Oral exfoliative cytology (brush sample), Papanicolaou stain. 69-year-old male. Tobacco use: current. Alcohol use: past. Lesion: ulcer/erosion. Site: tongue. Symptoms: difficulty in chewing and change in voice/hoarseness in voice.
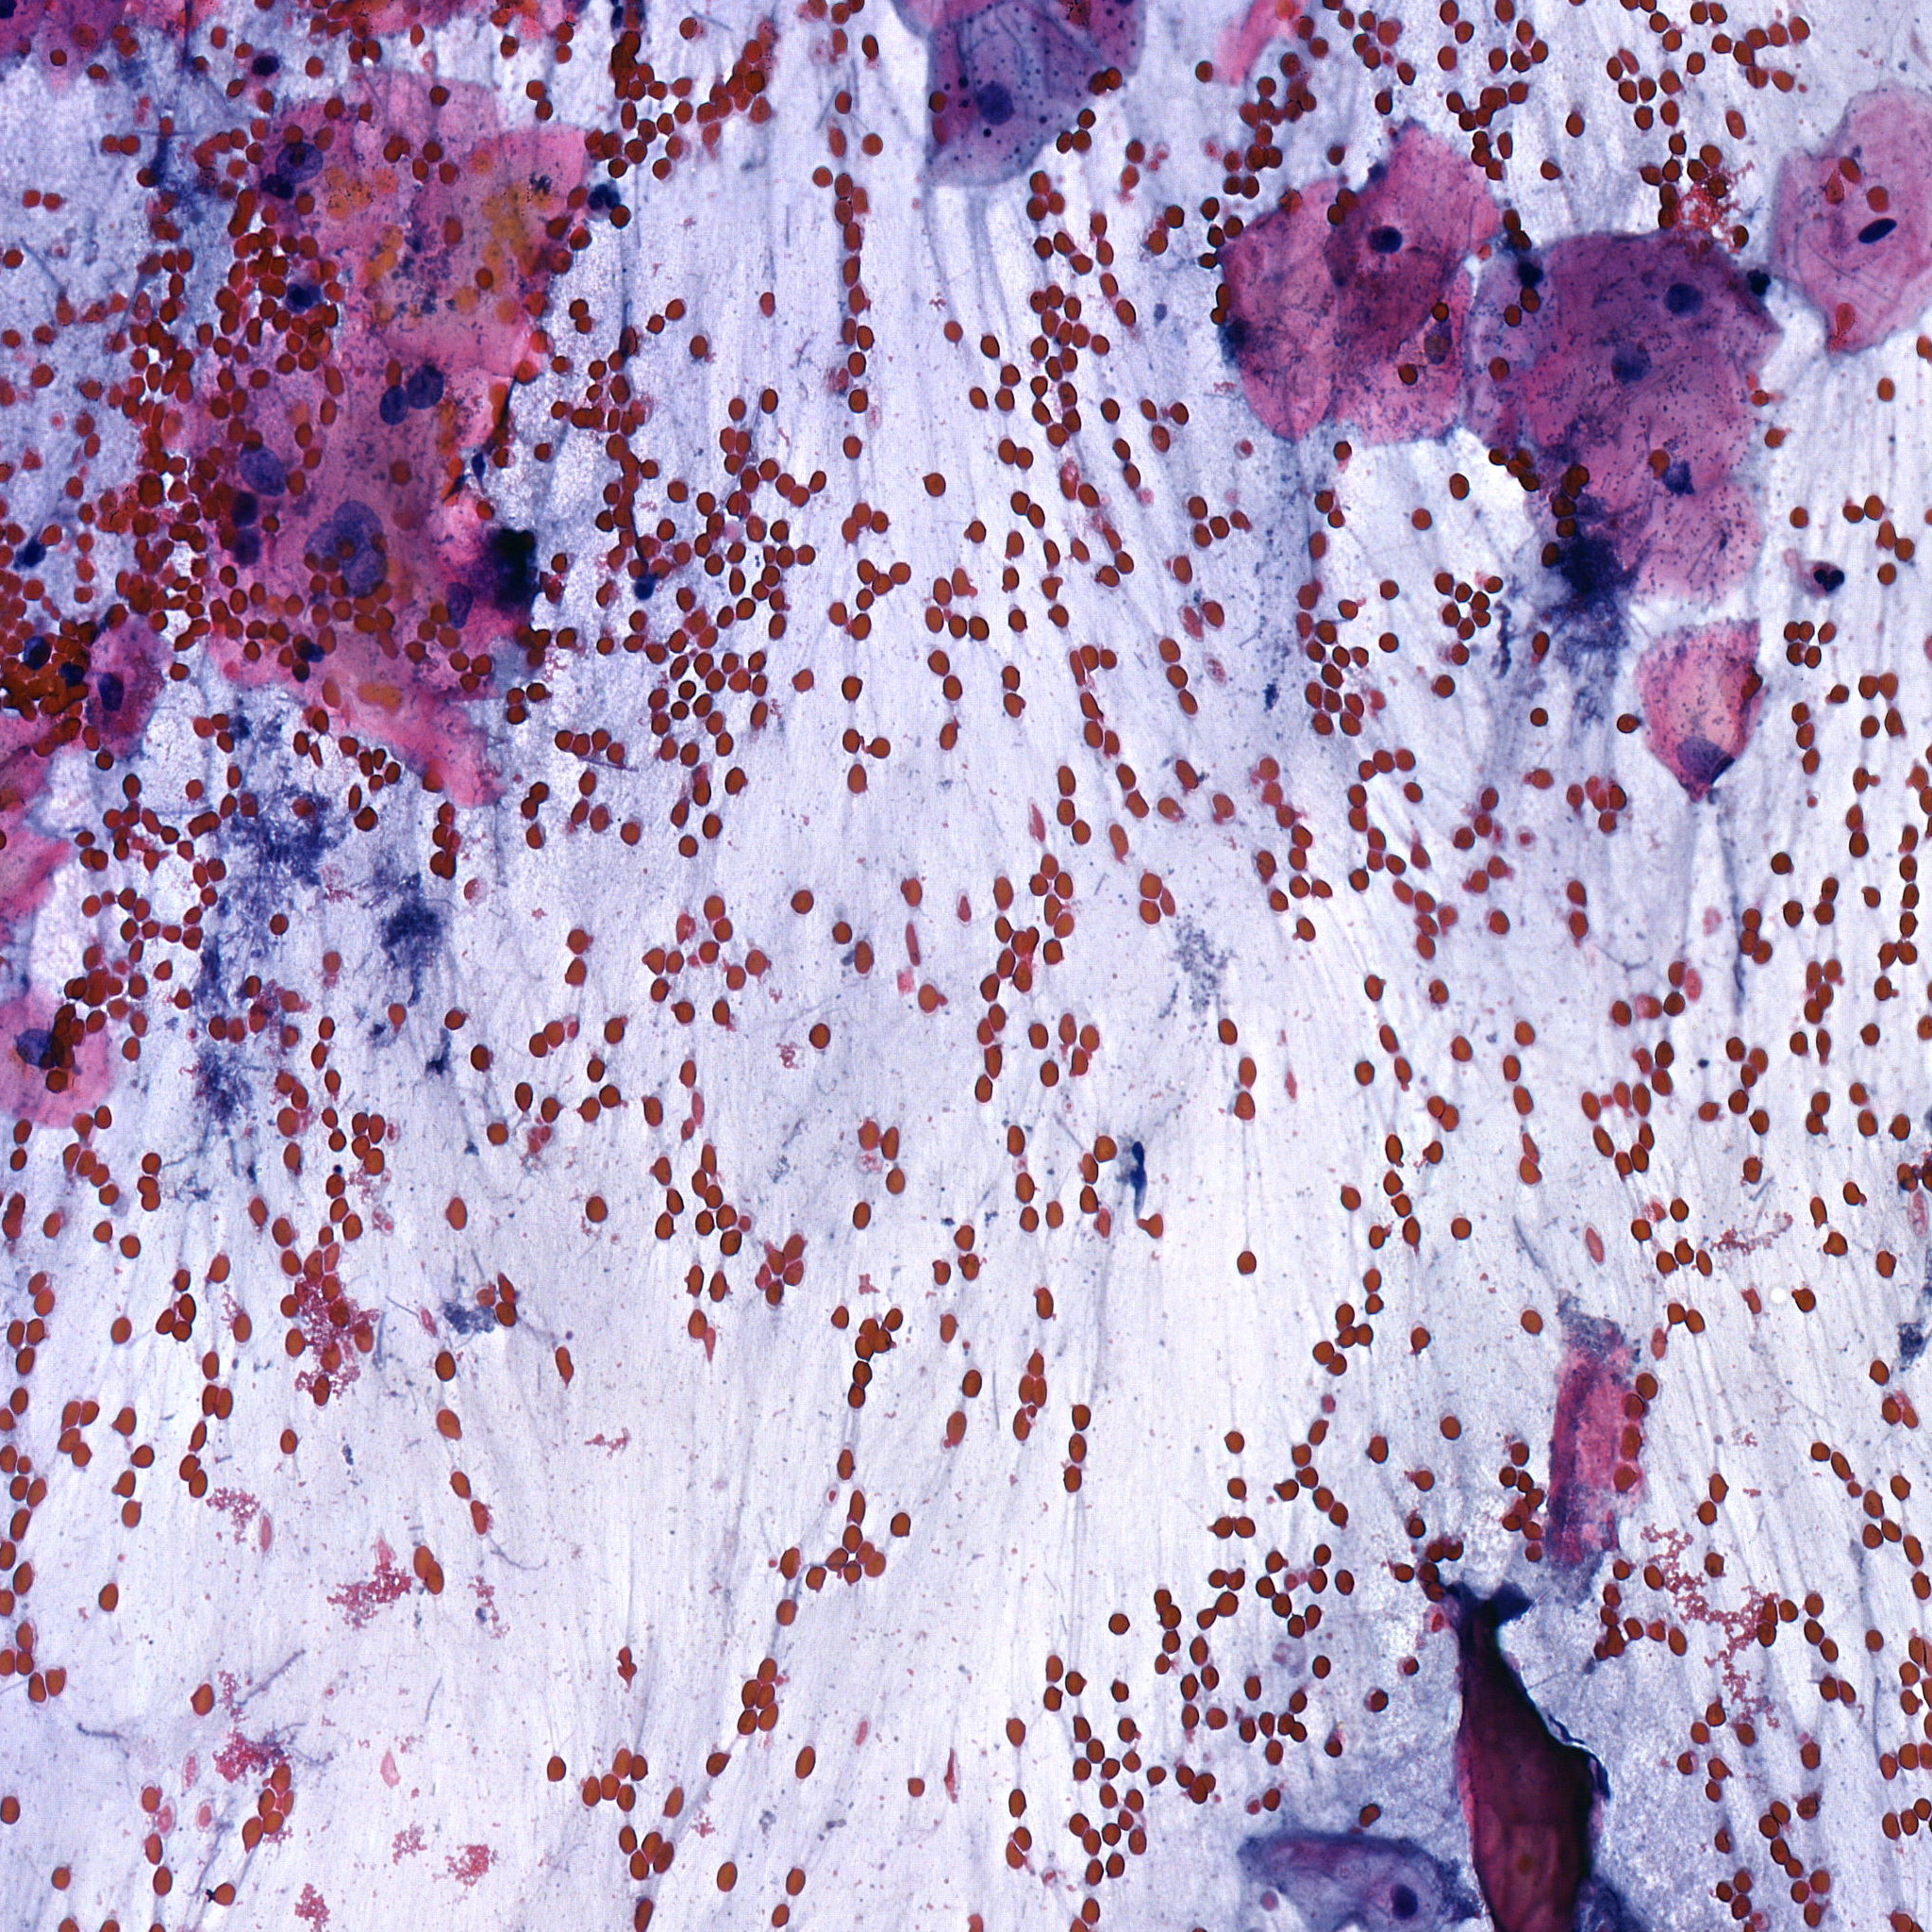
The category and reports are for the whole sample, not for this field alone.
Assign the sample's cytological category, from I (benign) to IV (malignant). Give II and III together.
Category II or III: mild changes up to atypical or suspicious cells, not definitely malignant.
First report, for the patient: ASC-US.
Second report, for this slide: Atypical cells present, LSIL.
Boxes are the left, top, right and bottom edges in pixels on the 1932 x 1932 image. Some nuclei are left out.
Nuclei: left=977, top=86, right=1014, bottom=125; left=275, top=142, right=324, bottom=182; left=1859, top=219, right=1896, bottom=241; left=1371, top=228, right=1403, bottom=251; left=1663, top=286, right=1704, bottom=318; left=1612, top=345, right=1650, bottom=378; left=408, top=370, right=443, bottom=407; left=380, top=386, right=408, bottom=424; left=240, top=443, right=285, bottom=493; left=446, top=583, right=472, bottom=626; left=99, top=675, right=123, bottom=711; left=1678, top=738, right=1723, bottom=777; left=16, top=1029, right=64, bottom=1067; left=1392, top=1887, right=1417, bottom=1917